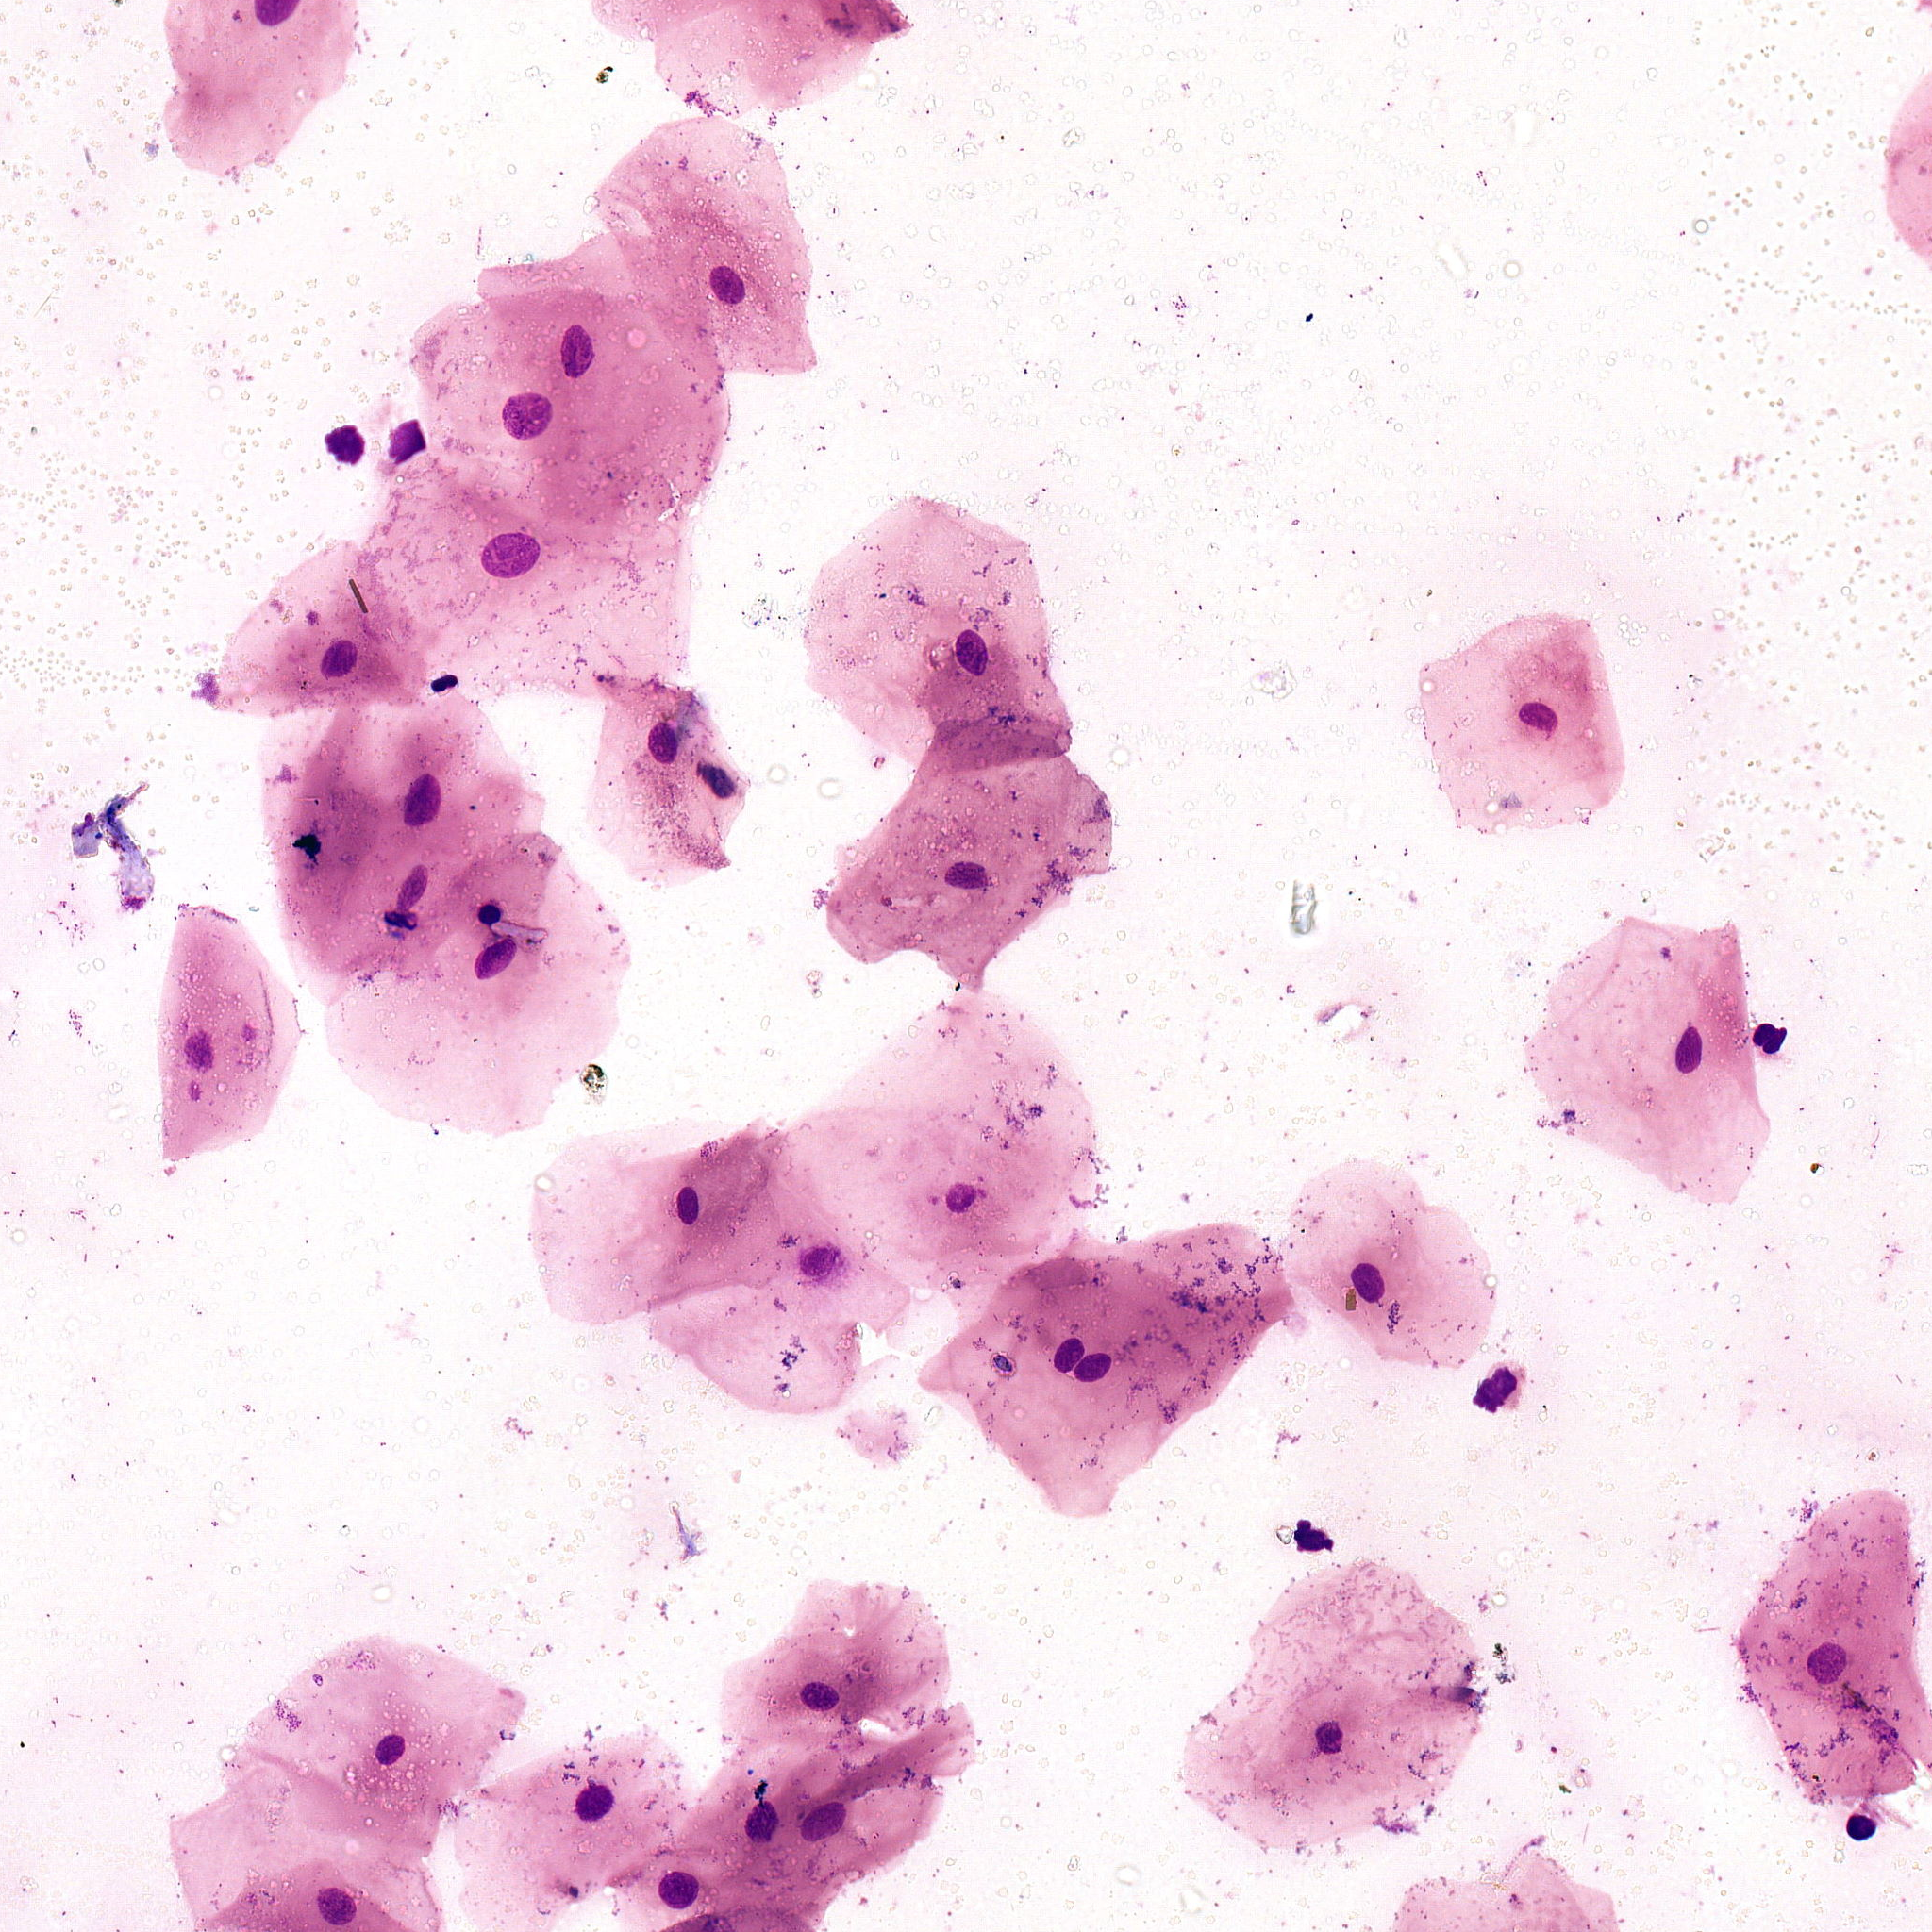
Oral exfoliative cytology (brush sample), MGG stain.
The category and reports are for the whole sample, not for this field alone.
Cytological category of the sample: I of IV, benign squamous cells without atypia.
Original report on the patient: Normal.
Later read of this slide: Inflammation.
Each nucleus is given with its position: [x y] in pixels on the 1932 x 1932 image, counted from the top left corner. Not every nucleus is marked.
Nuclei: [276 12]; [727 284]; [577 352]; [527 417]; [511 554]; [972 651]; [340 658]; [1537 716]; [663 743]; [422 800]; [965 875]; [412 887]; [496 960]; [1690 1051]; [199 1053]; [962 1198]; [689 1206]; [1368 1283]; [1070 1355]; [1093 1367]; [1827 1663]; [821 1697]; [1329 1738]; [391 1749]; [594 1803]; [824 1821]; [761 1822]; [679 1890]; [337 1907]